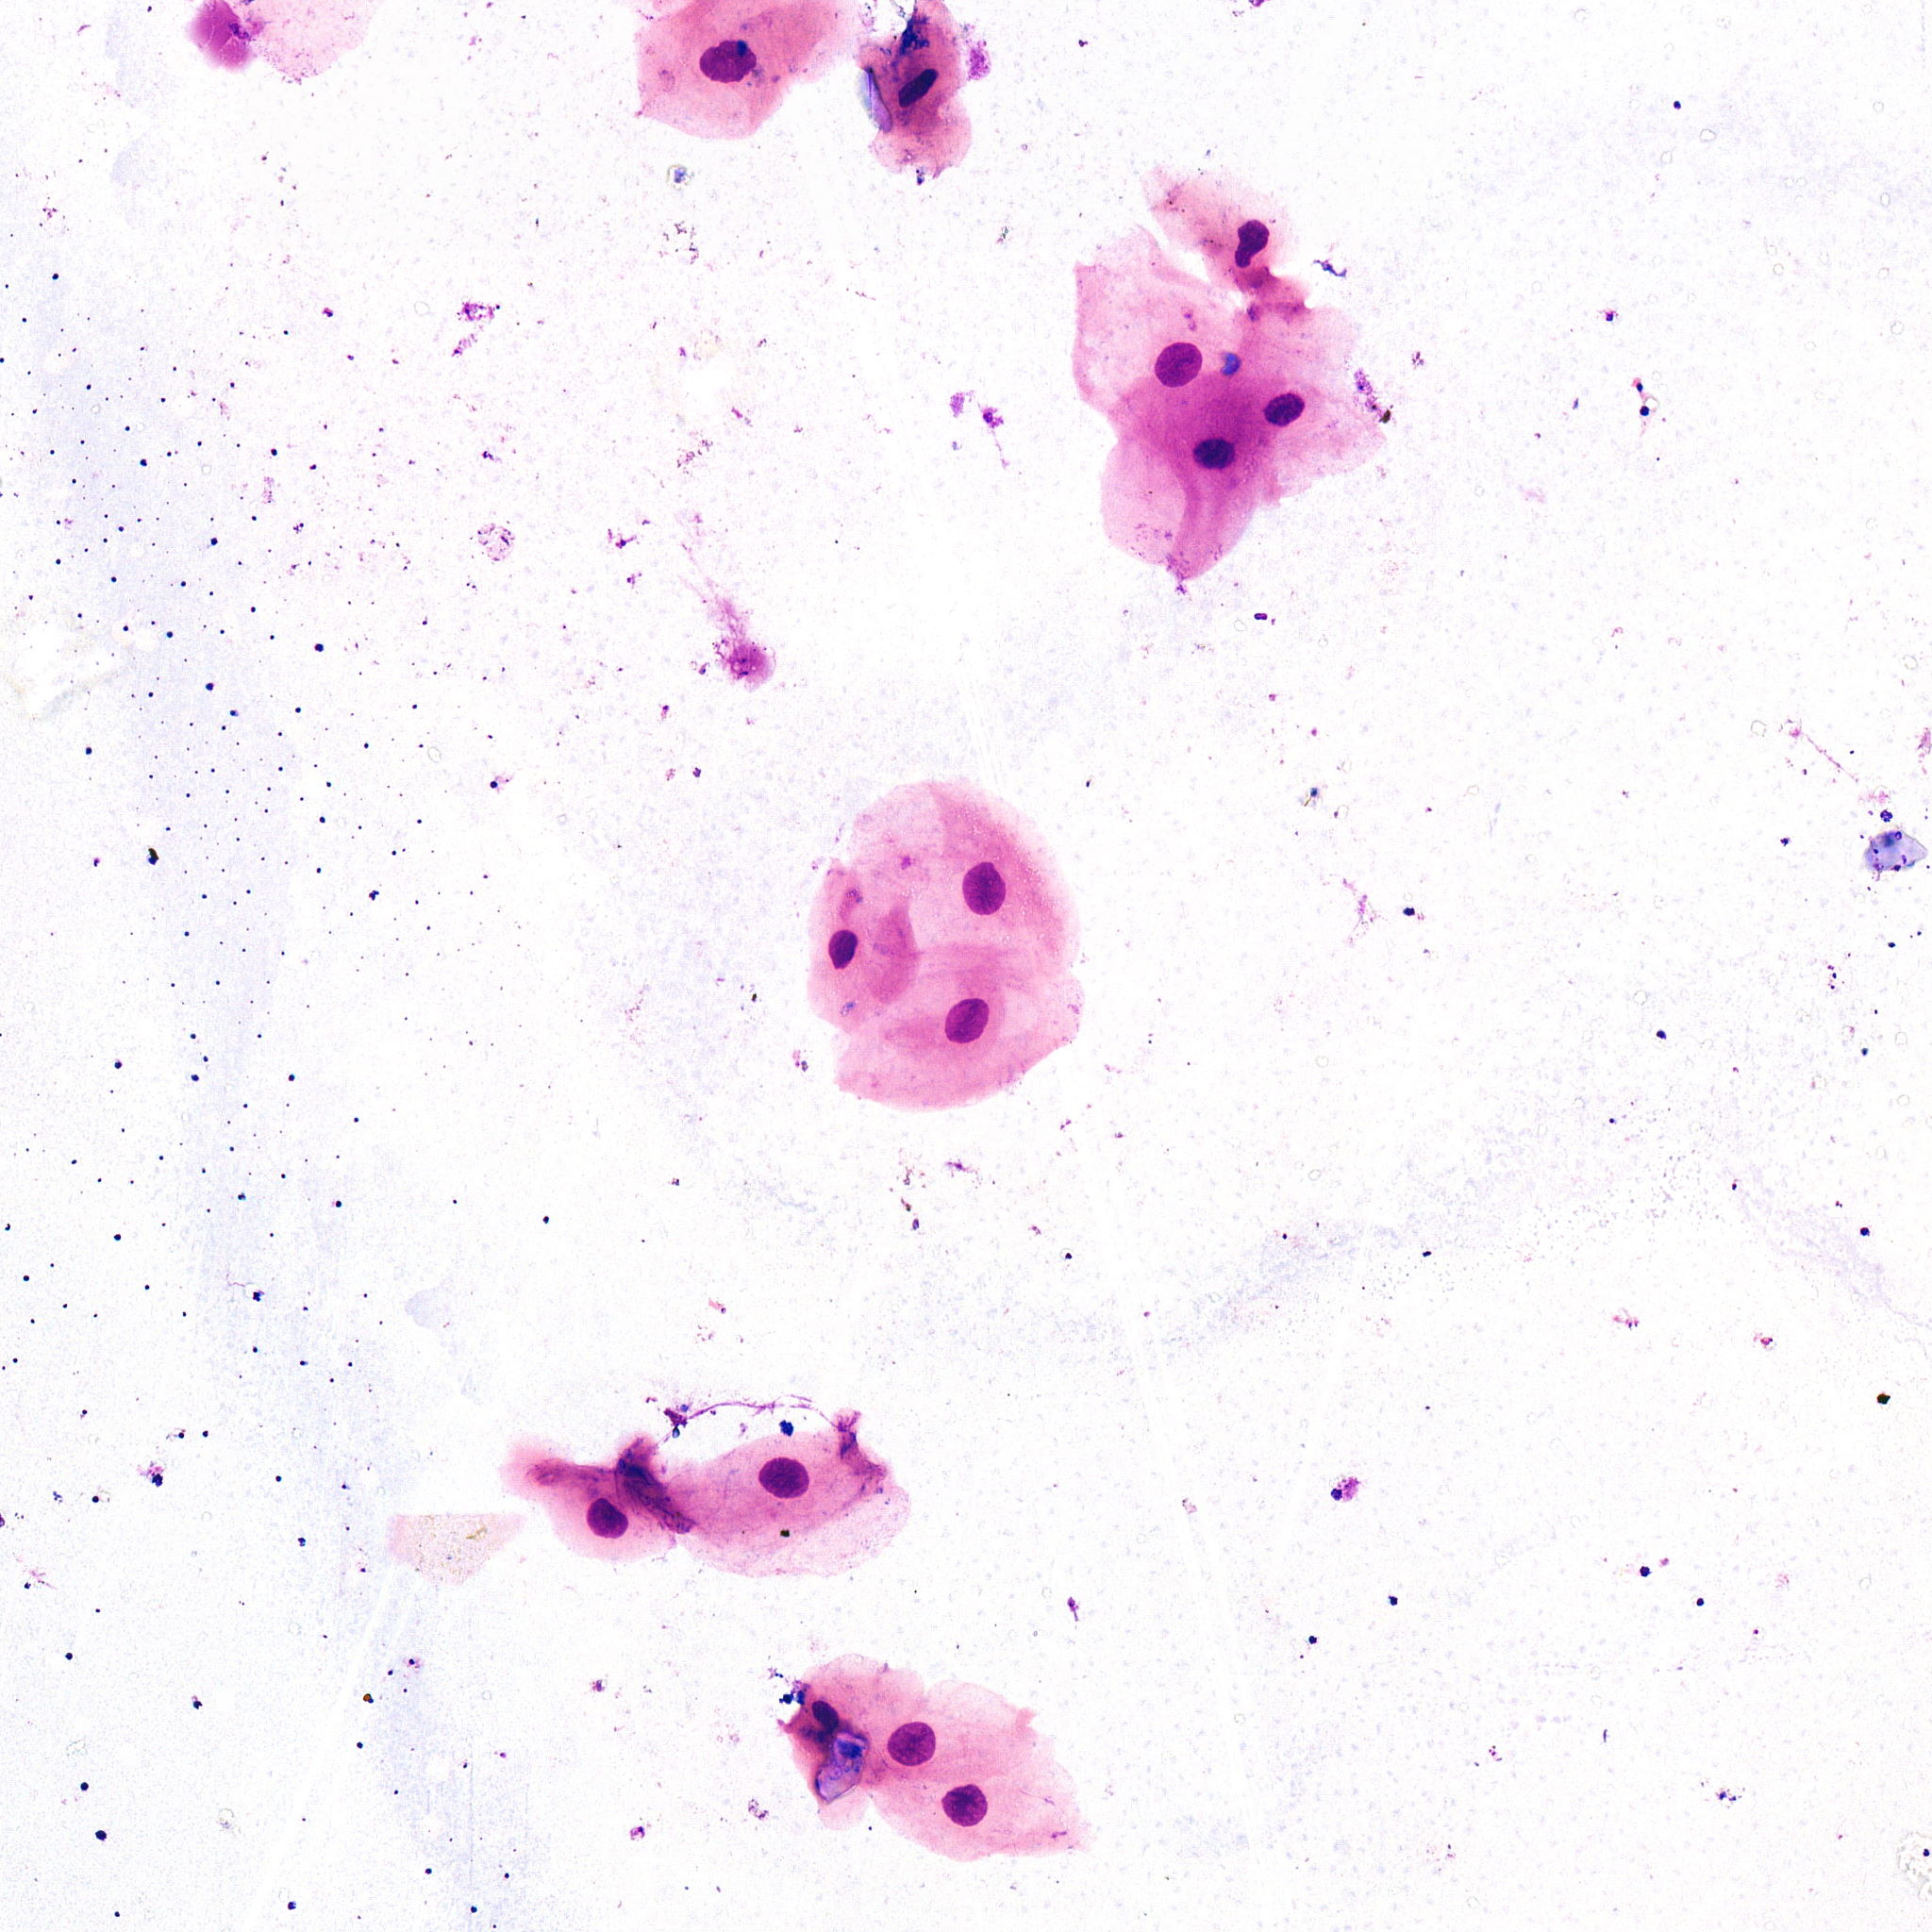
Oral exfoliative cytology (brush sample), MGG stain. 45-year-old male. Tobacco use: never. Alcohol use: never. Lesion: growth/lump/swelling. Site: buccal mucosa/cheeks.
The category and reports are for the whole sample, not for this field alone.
Cytological category of the sample: I of IV, normal or benign squamous epithelial cells, no cytological atypia.
Original report on the patient: Normal.
Later read of this slide: Normal.
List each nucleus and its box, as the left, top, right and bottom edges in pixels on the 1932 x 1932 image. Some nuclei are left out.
Nuclei: left=698, top=39, right=757, bottom=84; left=1237, top=222, right=1268, bottom=253; left=1154, top=342, right=1204, bottom=387; left=1265, top=392, right=1306, bottom=425; left=1194, top=438, right=1235, bottom=470; left=963, top=860, right=1004, bottom=917; left=827, top=929, right=859, bottom=971; left=944, top=997, right=989, bottom=1045; left=759, top=1455, right=811, bottom=1500; left=586, top=1497, right=627, bottom=1540; left=890, top=1722, right=936, bottom=1766; left=941, top=1783, right=989, bottom=1827